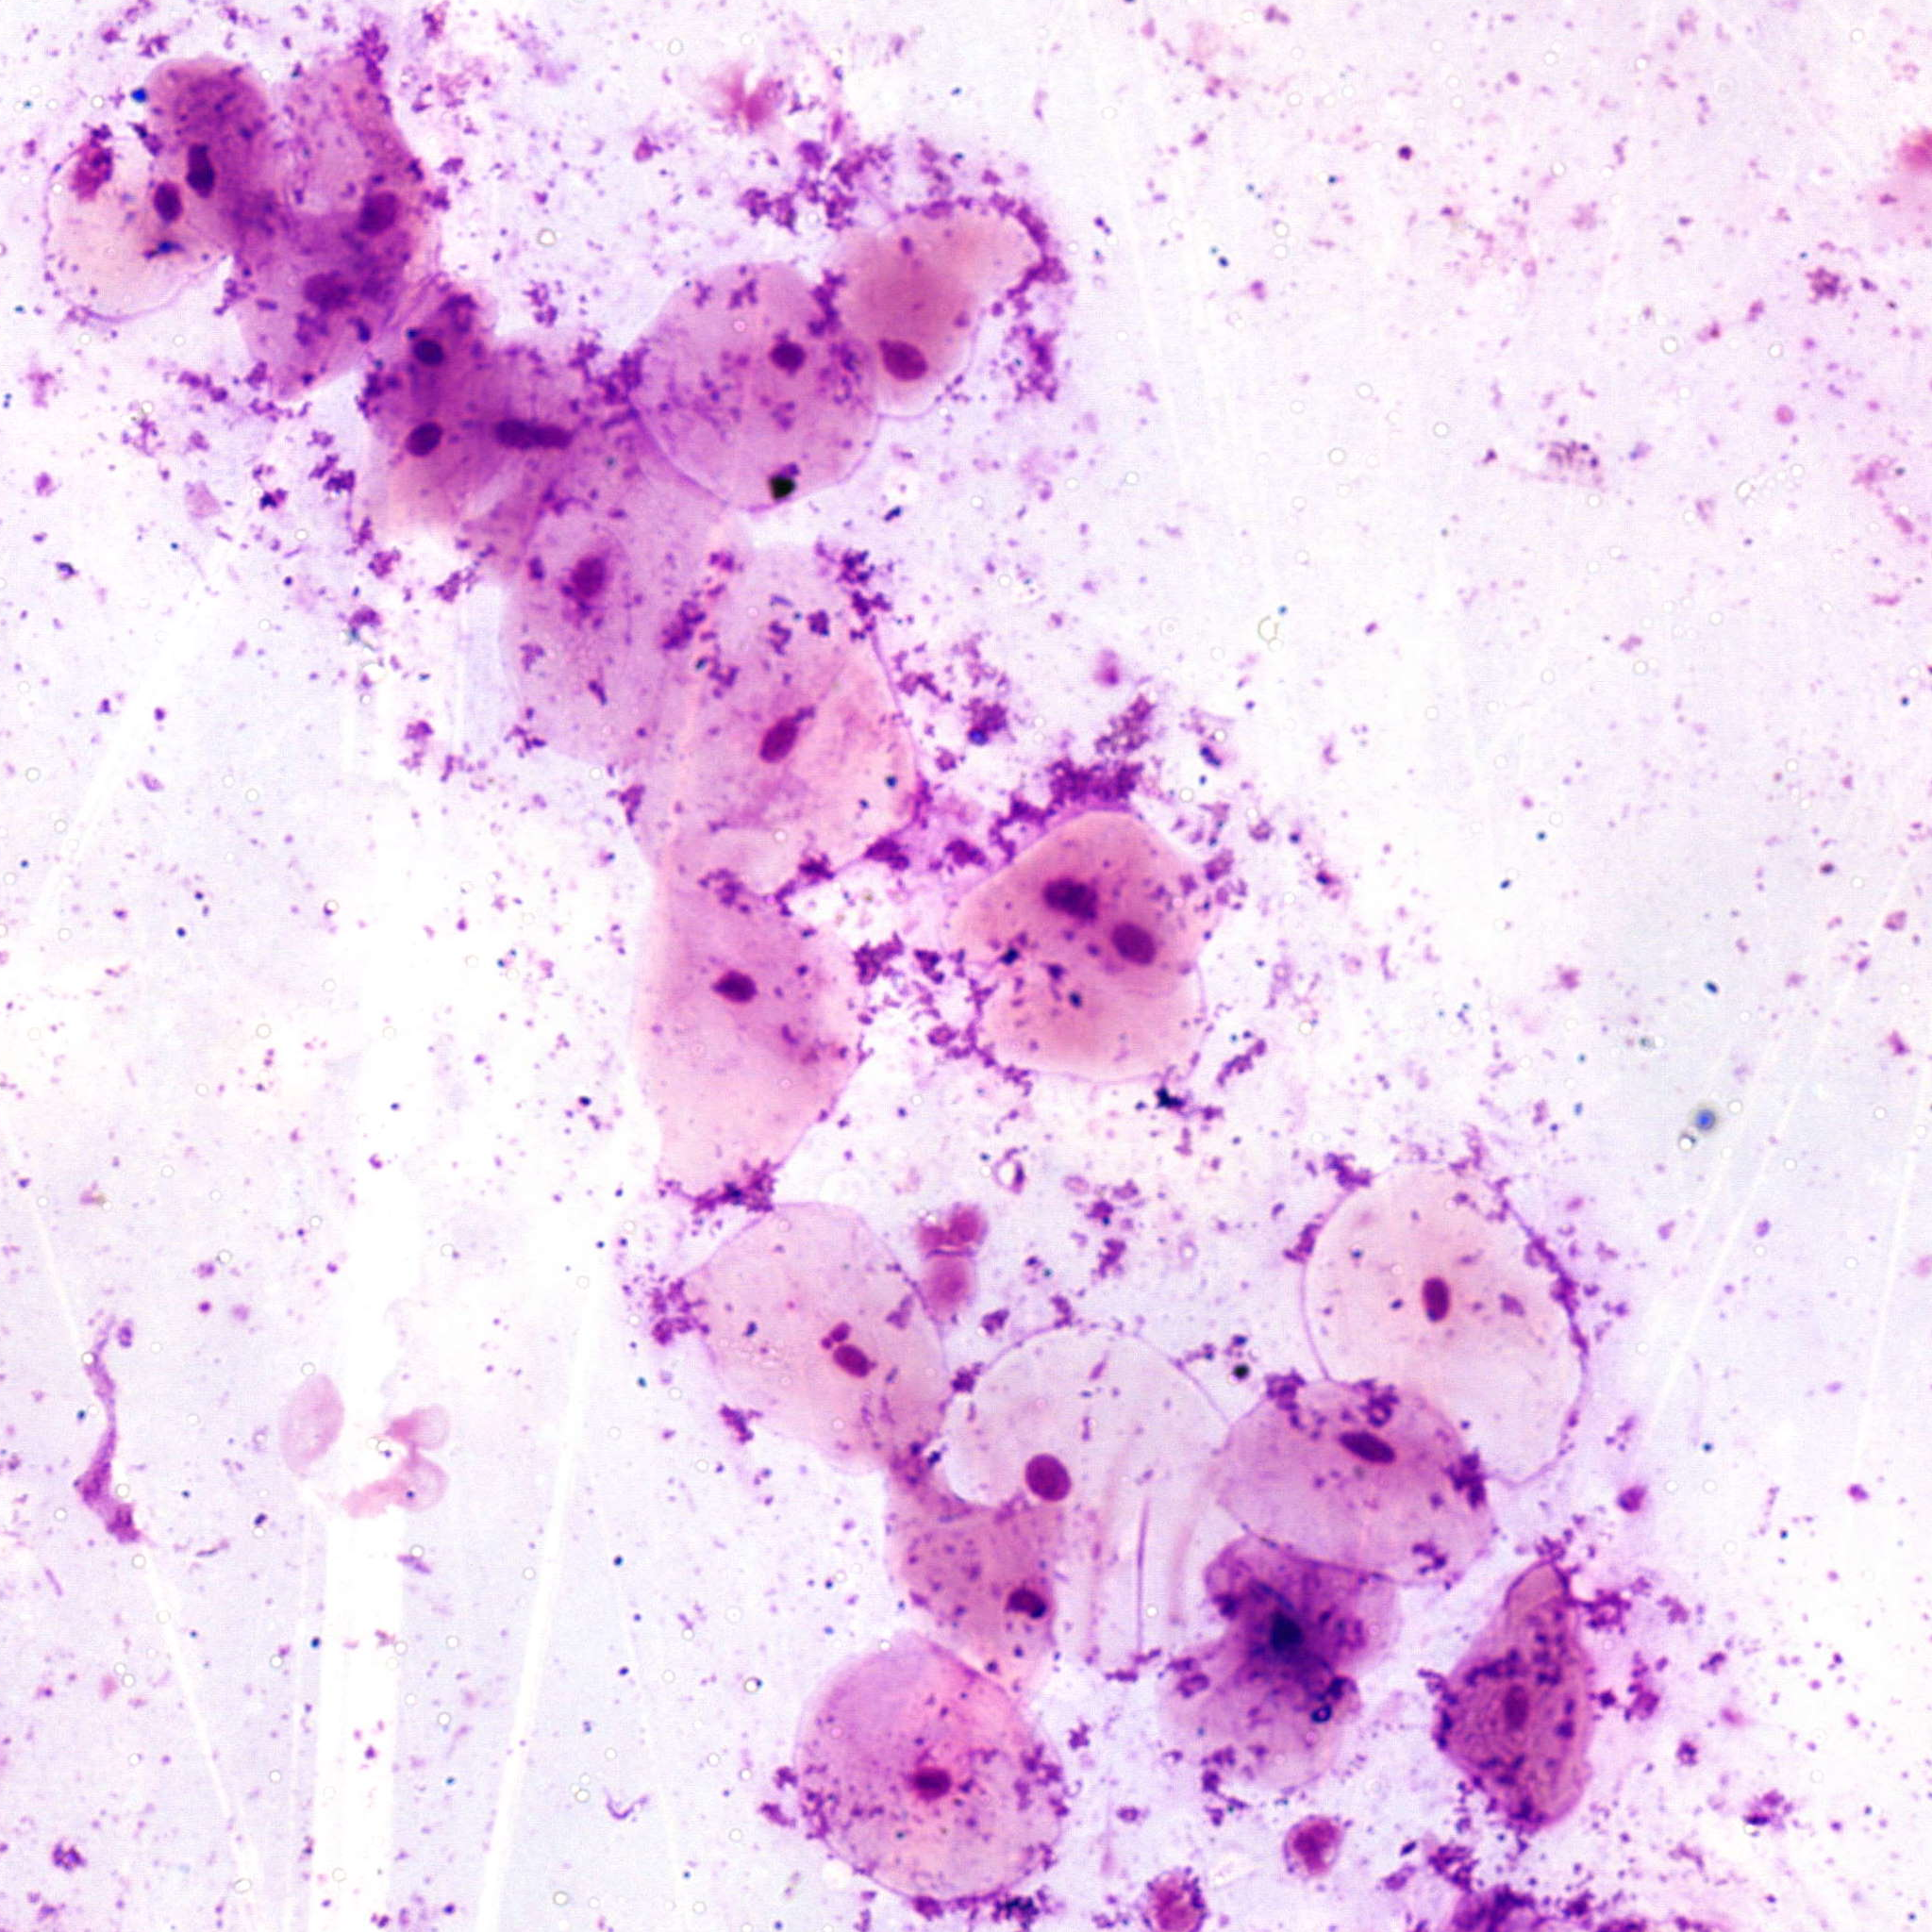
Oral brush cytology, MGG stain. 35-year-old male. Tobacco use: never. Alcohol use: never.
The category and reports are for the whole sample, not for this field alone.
Cytological category of the sample: I of IV, normal or benign squamous epithelial cells, no cytological atypia.
Original report on the patient: Normal.
Later read of this slide: Normal.
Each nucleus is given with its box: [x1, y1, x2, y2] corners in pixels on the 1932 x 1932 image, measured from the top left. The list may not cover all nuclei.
Nuclei: [189, 149, 211, 193]; [153, 180, 181, 220]; [358, 193, 396, 232]; [304, 272, 348, 303]; [415, 341, 442, 364]; [769, 342, 805, 372]; [877, 339, 928, 380]; [497, 422, 534, 447]; [404, 422, 444, 457]; [568, 554, 605, 599]; [758, 716, 799, 762]; [1110, 922, 1157, 964]; [709, 969, 758, 1004]; [1422, 1276, 1450, 1322]; [831, 1343, 875, 1377]; [1339, 1433, 1395, 1464]; [1024, 1454, 1071, 1500]; [1270, 1614, 1302, 1650]; [1503, 1683, 1529, 1729]; [913, 1765, 952, 1800]